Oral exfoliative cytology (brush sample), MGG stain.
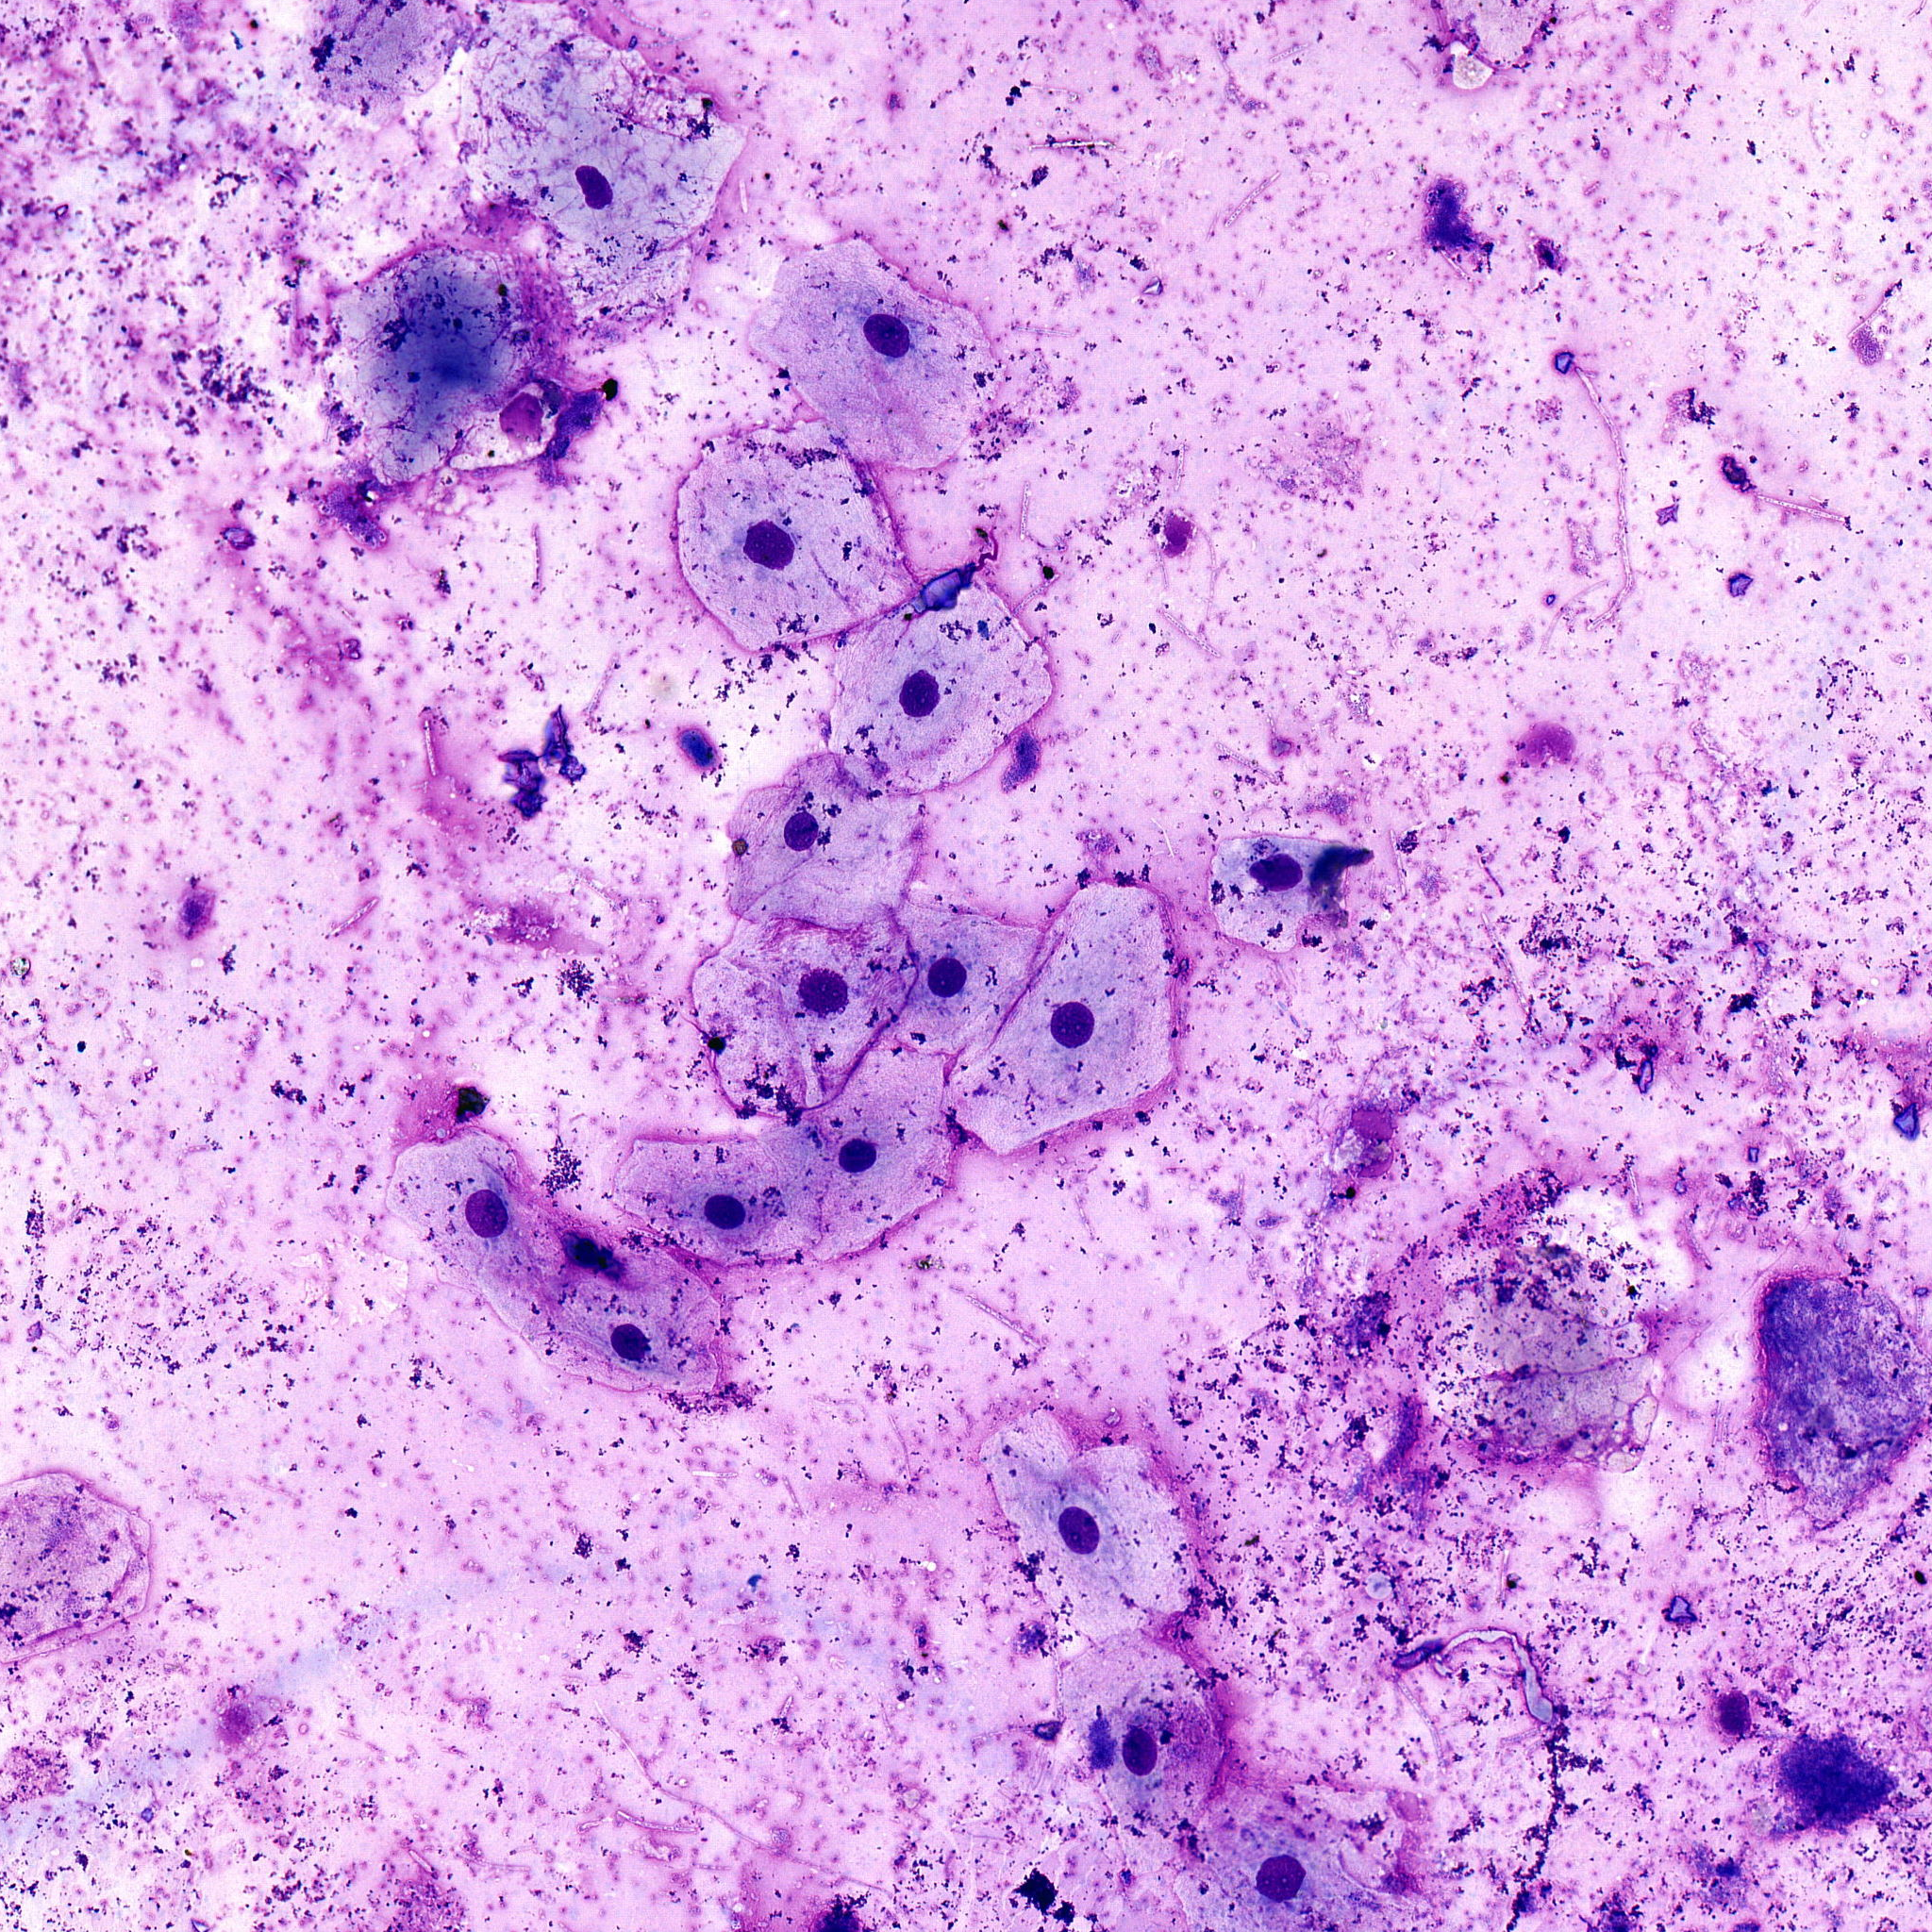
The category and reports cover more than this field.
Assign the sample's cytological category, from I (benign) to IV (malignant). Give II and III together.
Category II or III: changes from mild to suspicious, short of a definite malignant diagnosis.
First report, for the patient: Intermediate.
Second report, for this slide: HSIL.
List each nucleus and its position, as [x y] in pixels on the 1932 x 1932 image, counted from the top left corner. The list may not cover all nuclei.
Nuclei: [594 188]; [886 336]; [1178 536]; [768 545]; [919 692]; [801 831]; [1276 873]; [947 978]; [823 991]; [1073 1026]; [858 1155]; [725 1213]; [486 1214]; [630 1343]; [1079 1531]; [1140 1750]; [1282 1878]